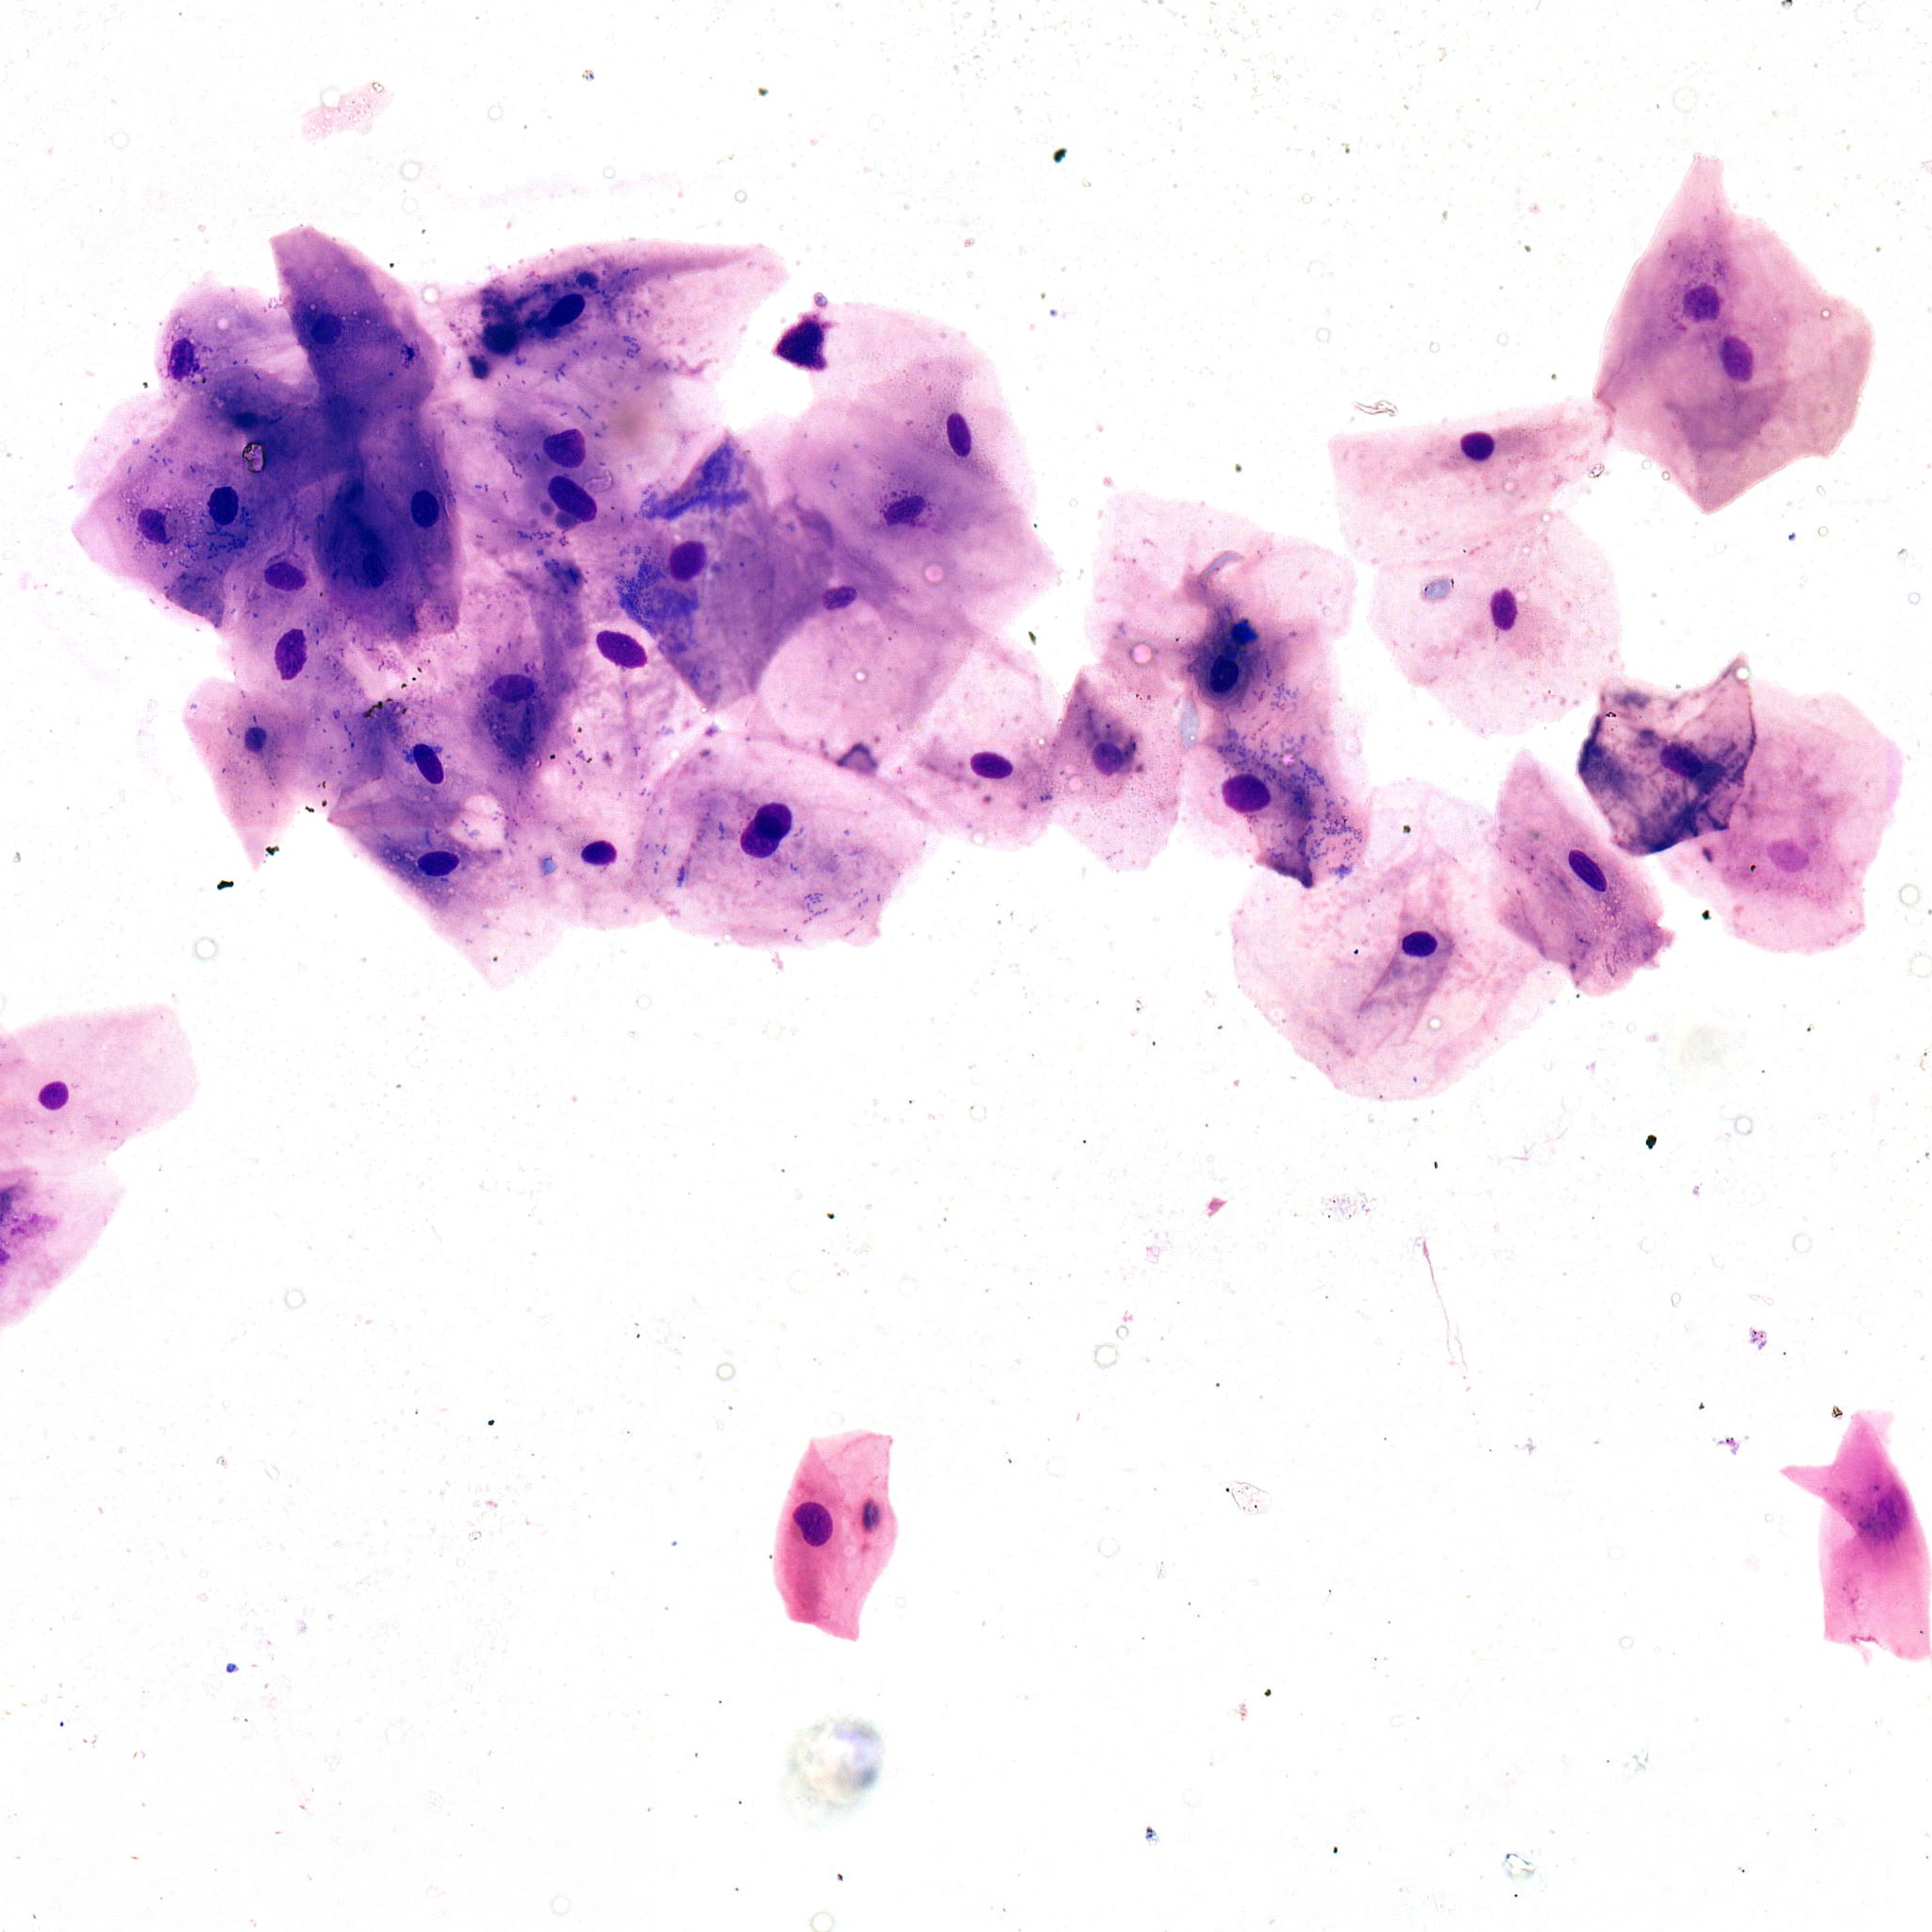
Oral brush cytology, May-Grünwald-Giemsa stain.
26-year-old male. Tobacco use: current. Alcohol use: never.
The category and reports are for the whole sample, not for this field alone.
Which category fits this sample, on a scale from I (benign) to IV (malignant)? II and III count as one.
Category I: normal or benign squamous epithelial cells, no cytological atypia.
First report, for the patient: Normal.
Second report, for this slide: NILM.
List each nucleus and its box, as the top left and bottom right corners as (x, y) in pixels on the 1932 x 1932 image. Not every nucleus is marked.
Nuclei: (1682, 284), (1721, 321); (547, 295), (584, 325); (312, 314), (341, 341); (1720, 336), (1754, 381); (171, 340), (193, 382); (945, 412), (973, 458); (1459, 431), (1494, 461); (543, 428), (585, 468); (549, 475), (596, 519); (209, 487), (238, 525); (410, 489), (439, 528); (883, 496), (930, 525); (137, 508), (169, 544); (668, 540), (707, 581); (263, 559), (307, 591); (822, 586), (857, 610); (1490, 588), (1518, 630); (595, 629), (647, 669); (274, 628), (307, 679); (1207, 657), (1241, 695); (489, 674), (535, 703); (243, 725), (267, 753); (1093, 741), (1124, 774); (1660, 747), (1700, 777); (408, 743), (444, 784); (970, 751), (1013, 779); (1221, 774), (1271, 814); (740, 802), (791, 858); (580, 840), (617, 866); (1768, 841), (1809, 873); (417, 850), (459, 878); (1567, 850), (1608, 891); (1400, 930), (1438, 958); (37, 1080), (69, 1109); (862, 1501), (880, 1527); (792, 1500), (833, 1546)